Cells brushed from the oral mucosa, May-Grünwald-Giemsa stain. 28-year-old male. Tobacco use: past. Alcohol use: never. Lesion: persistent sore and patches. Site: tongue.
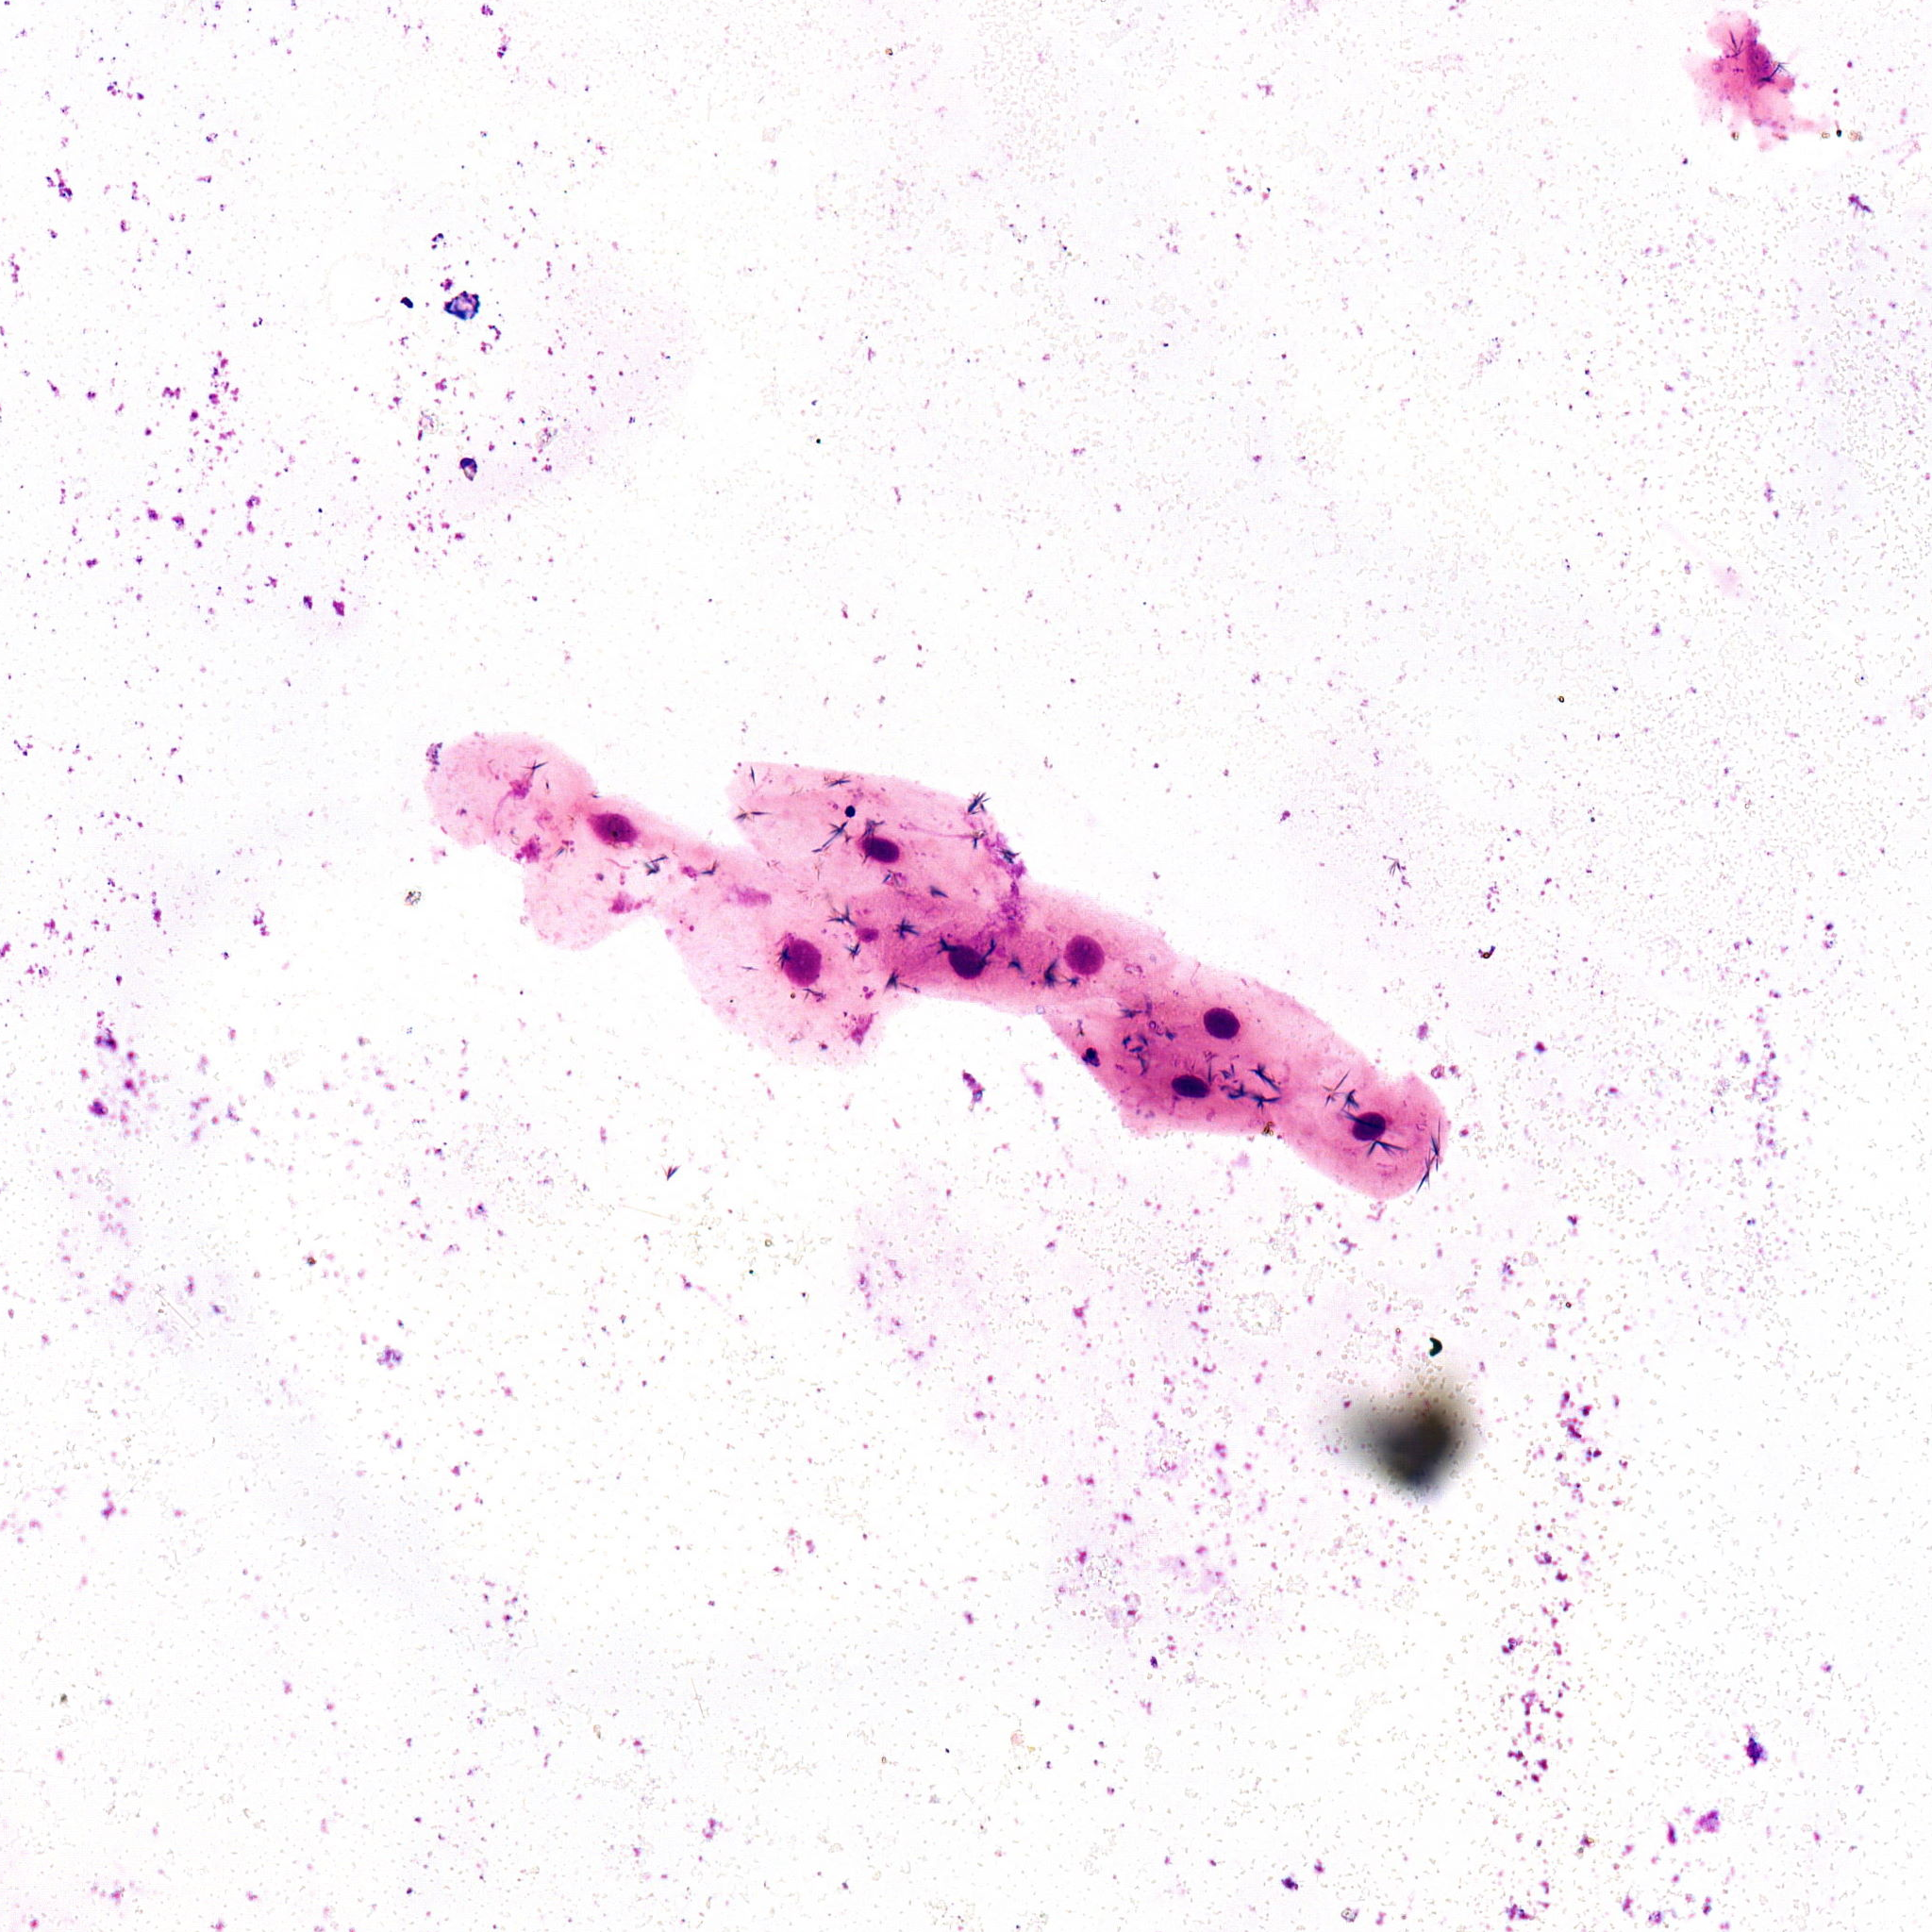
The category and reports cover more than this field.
Cytological category of the sample: I of IV, benign squamous cells without atypia.
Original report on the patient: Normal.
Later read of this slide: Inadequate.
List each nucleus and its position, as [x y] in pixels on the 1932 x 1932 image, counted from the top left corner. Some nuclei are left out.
Nuclei: [615 830]; [880 847]; [1084 955]; [800 960]; [964 960]; [1222 1023]; [1190 1086]; [1369 1126]